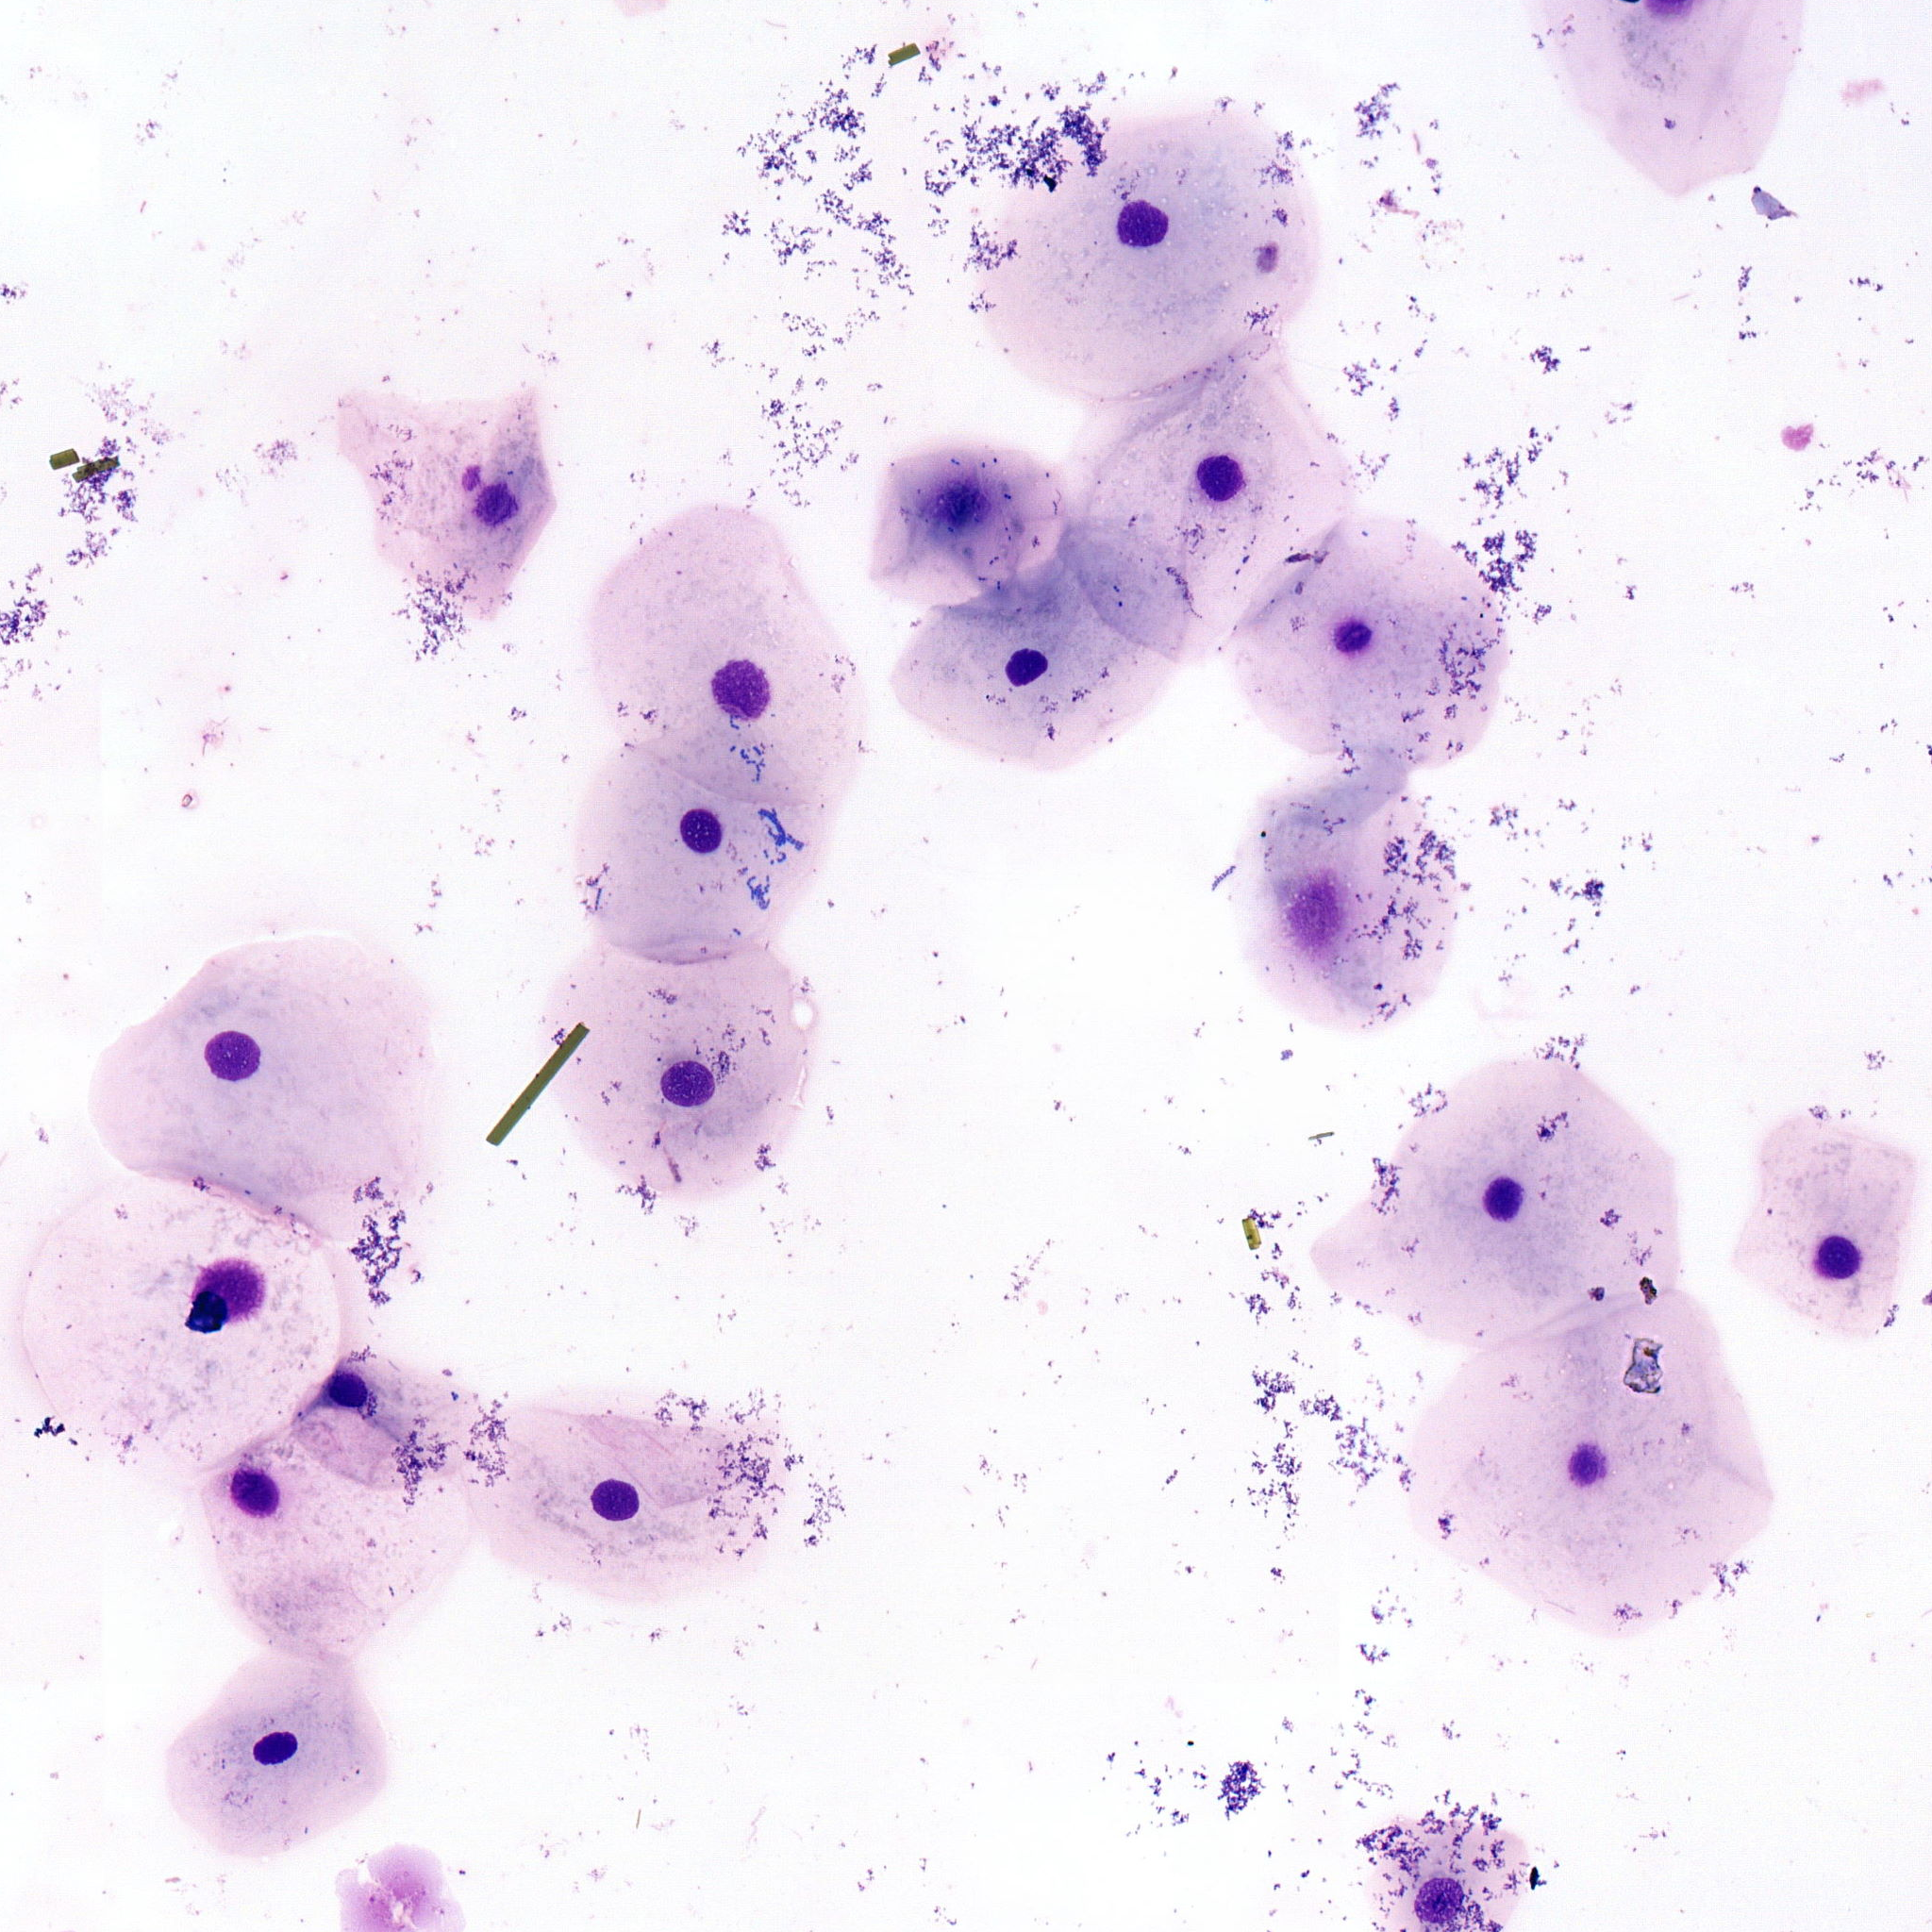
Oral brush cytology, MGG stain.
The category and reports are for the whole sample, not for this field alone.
Cytological category of the sample: I of IV, benign squamous cells without atypia.
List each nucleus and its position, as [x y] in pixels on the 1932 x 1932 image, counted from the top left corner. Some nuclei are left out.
Nuclei: [1142 224]; [1220 478]; [497 504]; [958 506]; [1352 636]; [1026 667]; [742 690]; [701 831]; [232 1056]; [687 1083]; [1503 1199]; [1838 1257]; [207 1313]; [347 1388]; [1587 1465]; [254 1491]; [614 1500]; [275 1748]; [1438 1901]
Patient's initial cytology report: Normal.
Review of this slide: NILM.